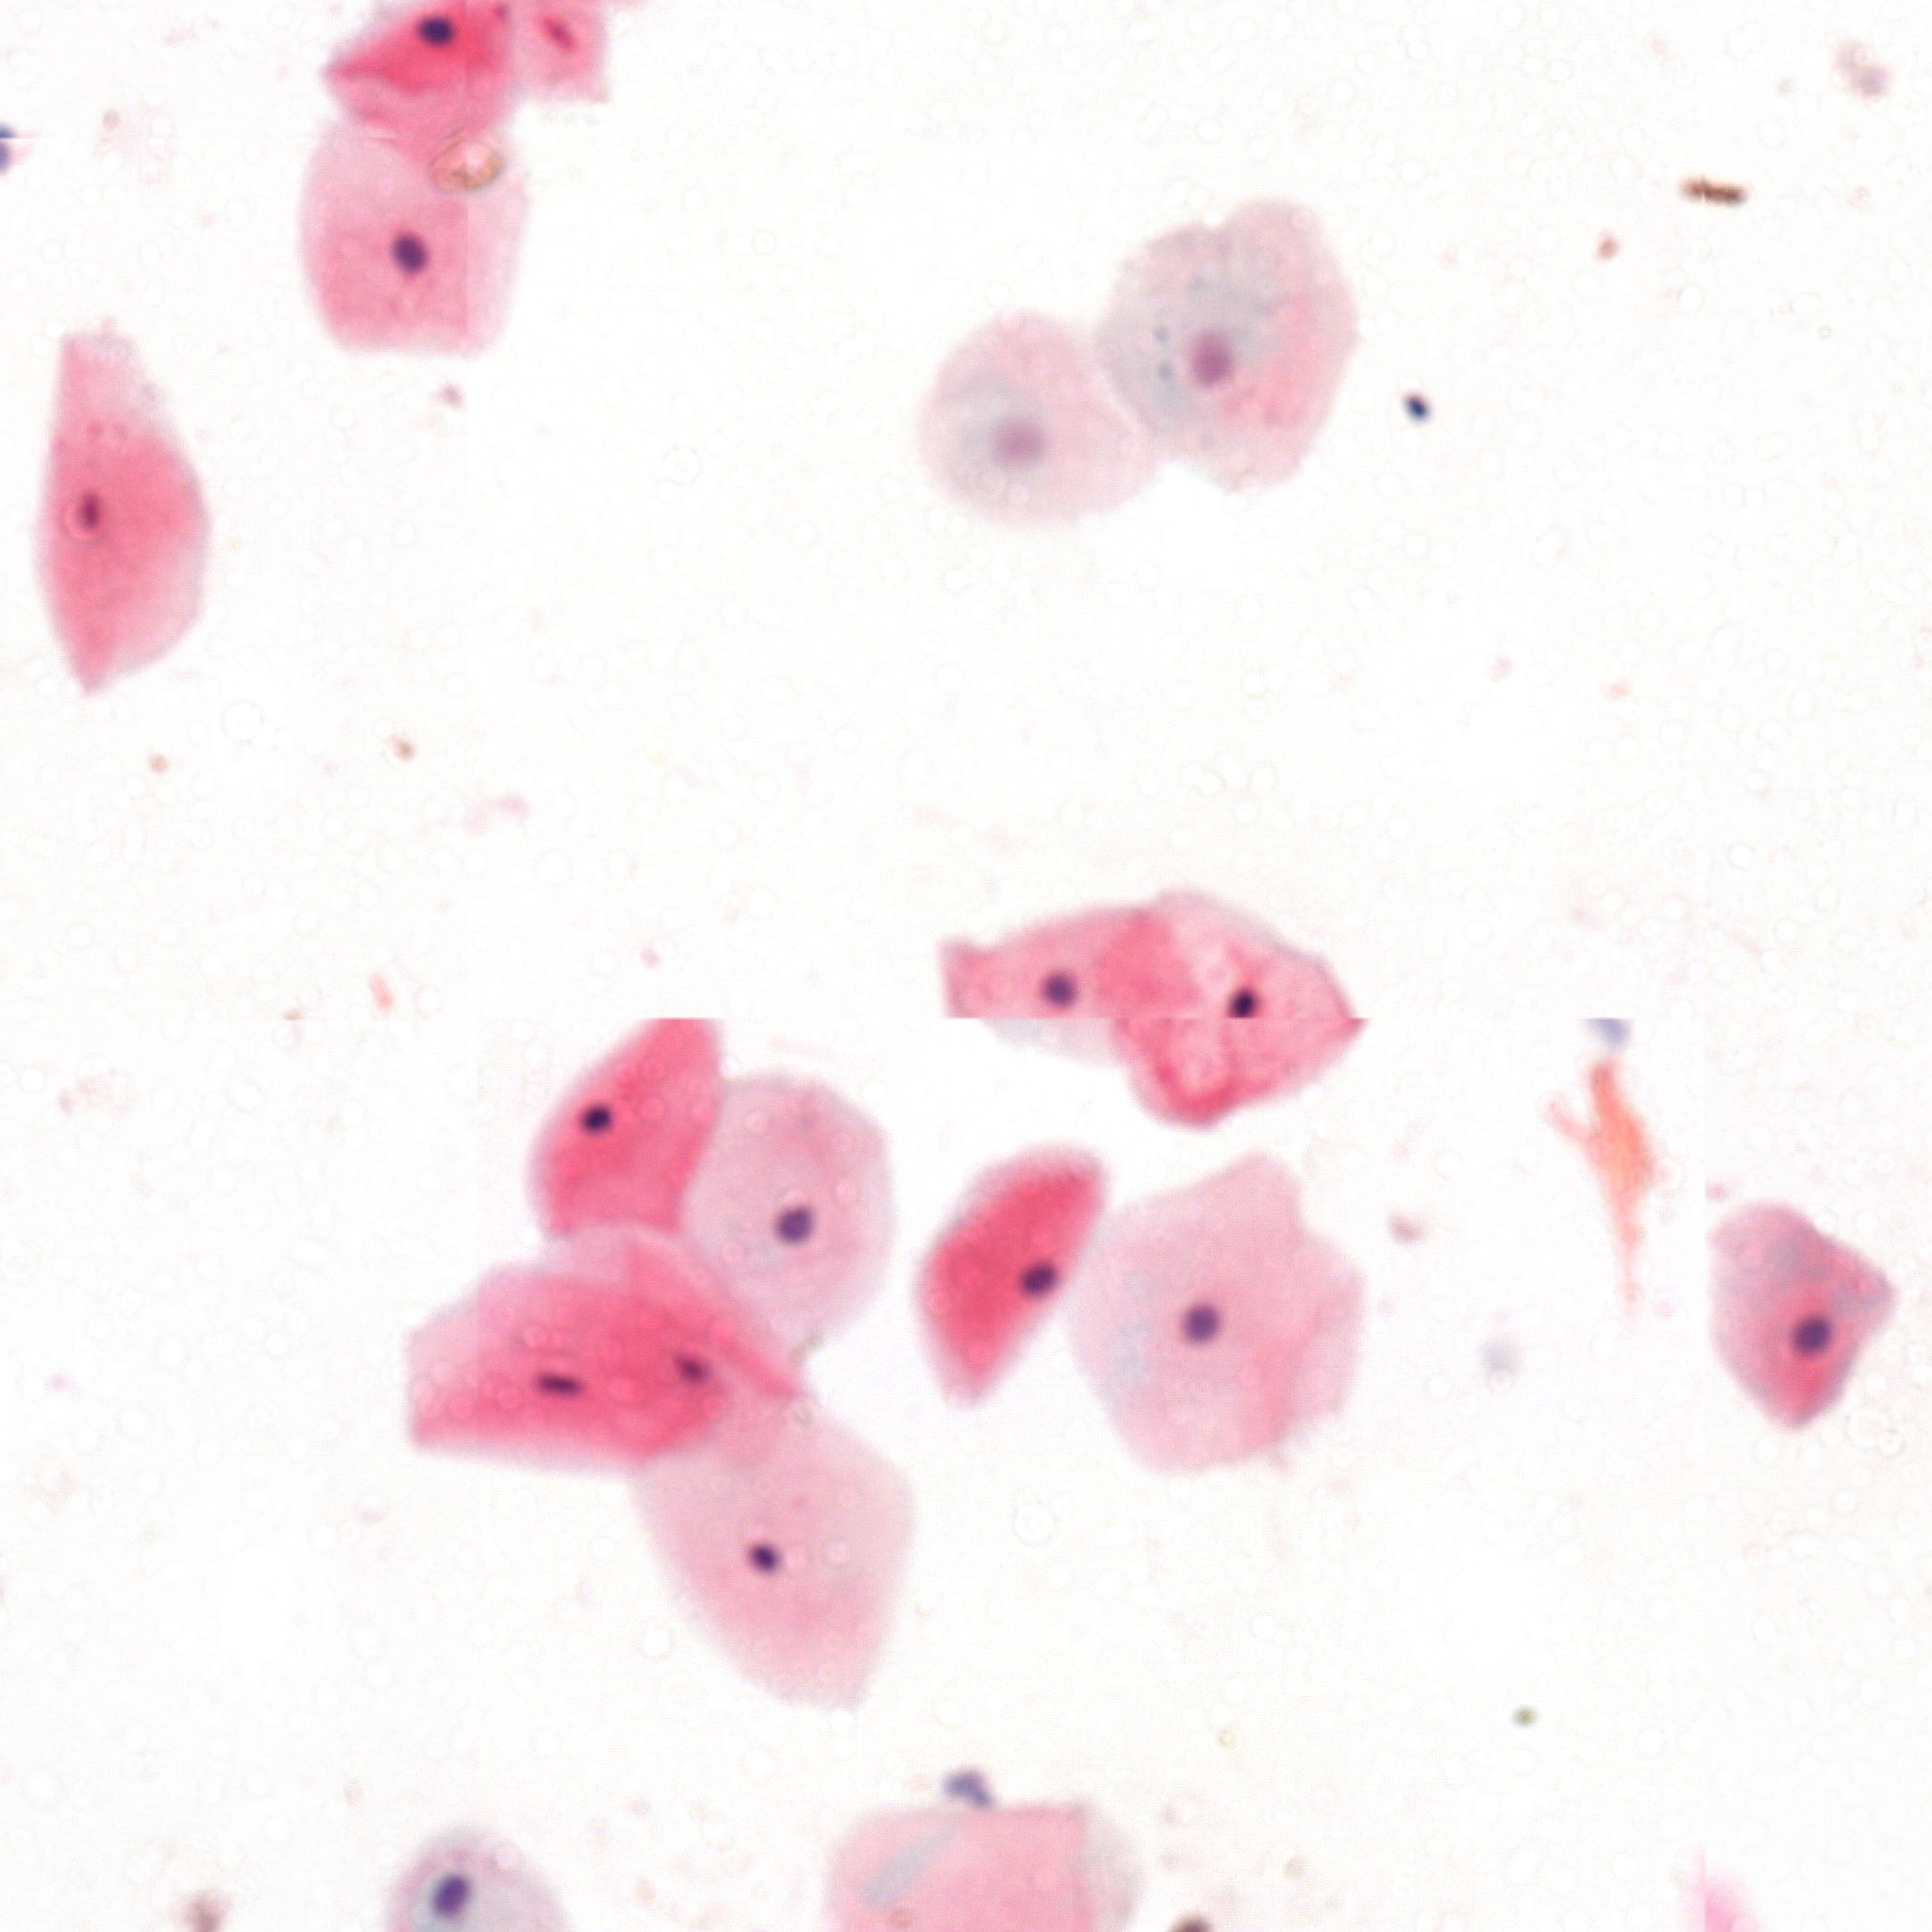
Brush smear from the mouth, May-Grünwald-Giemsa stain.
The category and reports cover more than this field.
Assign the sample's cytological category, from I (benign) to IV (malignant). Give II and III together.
Category I: benign squamous cells without atypia.
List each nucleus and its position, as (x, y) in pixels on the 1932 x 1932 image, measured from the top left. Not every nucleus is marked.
Nuclei: (435, 29); (559, 31); (411, 251); (1209, 359); (1016, 444); (90, 513); (1061, 990); (1242, 1004); (596, 1119); (794, 1224); (1041, 1279); (1203, 1323); (1813, 1336); (690, 1367); (562, 1385); (764, 1557); (452, 1893)
Original report on the patient: Normal.
Later read of this slide: NILM.